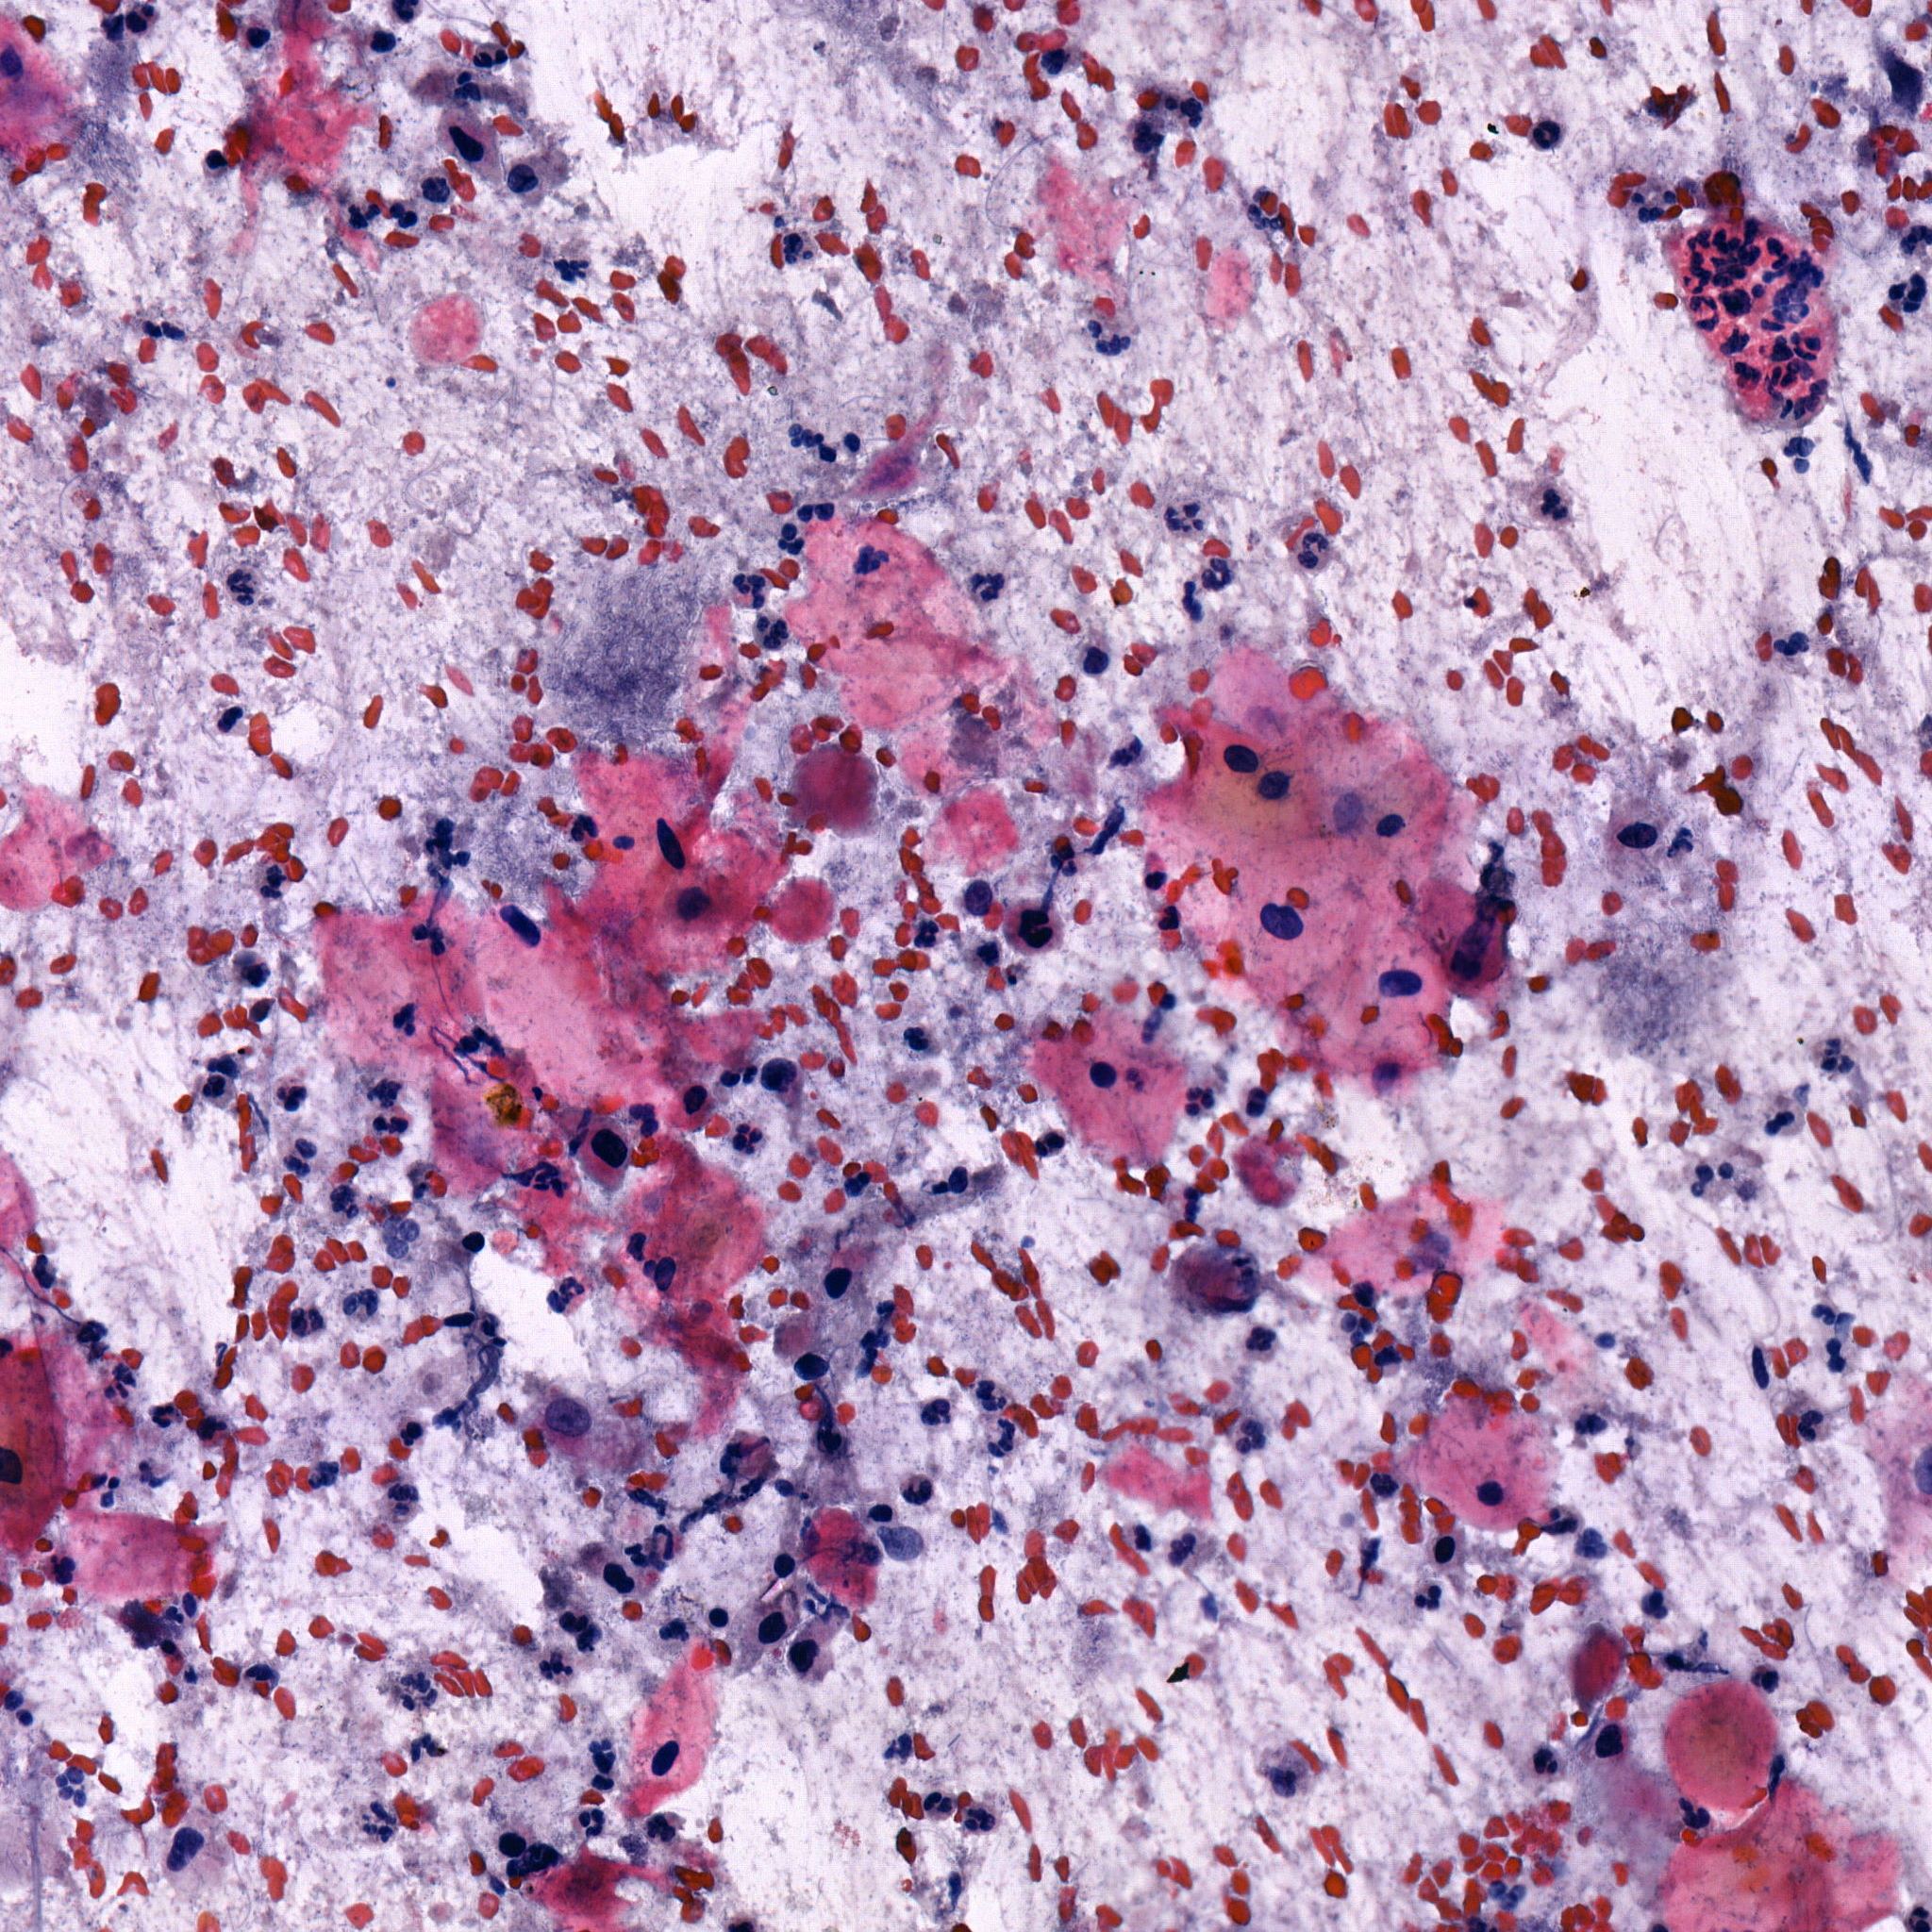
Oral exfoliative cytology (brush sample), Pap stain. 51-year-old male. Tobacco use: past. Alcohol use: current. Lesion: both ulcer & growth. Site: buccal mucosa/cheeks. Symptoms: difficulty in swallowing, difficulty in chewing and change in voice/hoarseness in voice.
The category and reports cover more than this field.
Cytological category of the sample: IV of IV, malignant cells.
Patient's initial cytology report: Squamous cell carcinoma.
Review of this slide: SCC.
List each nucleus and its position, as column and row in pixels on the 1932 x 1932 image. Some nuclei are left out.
Nuclei: column 10, row 60; column 1241, row 758; column 1274, row 784; column 1347, row 812; column 1391, row 824; column 693, row 903; column 1282, row 921; column 1399, row 983; column 1103, row 1075; column 694, row 1099; column 609, row 1148; column 567, row 1416; column 11, row 1465; column 1490, row 1493; column 664, row 1758